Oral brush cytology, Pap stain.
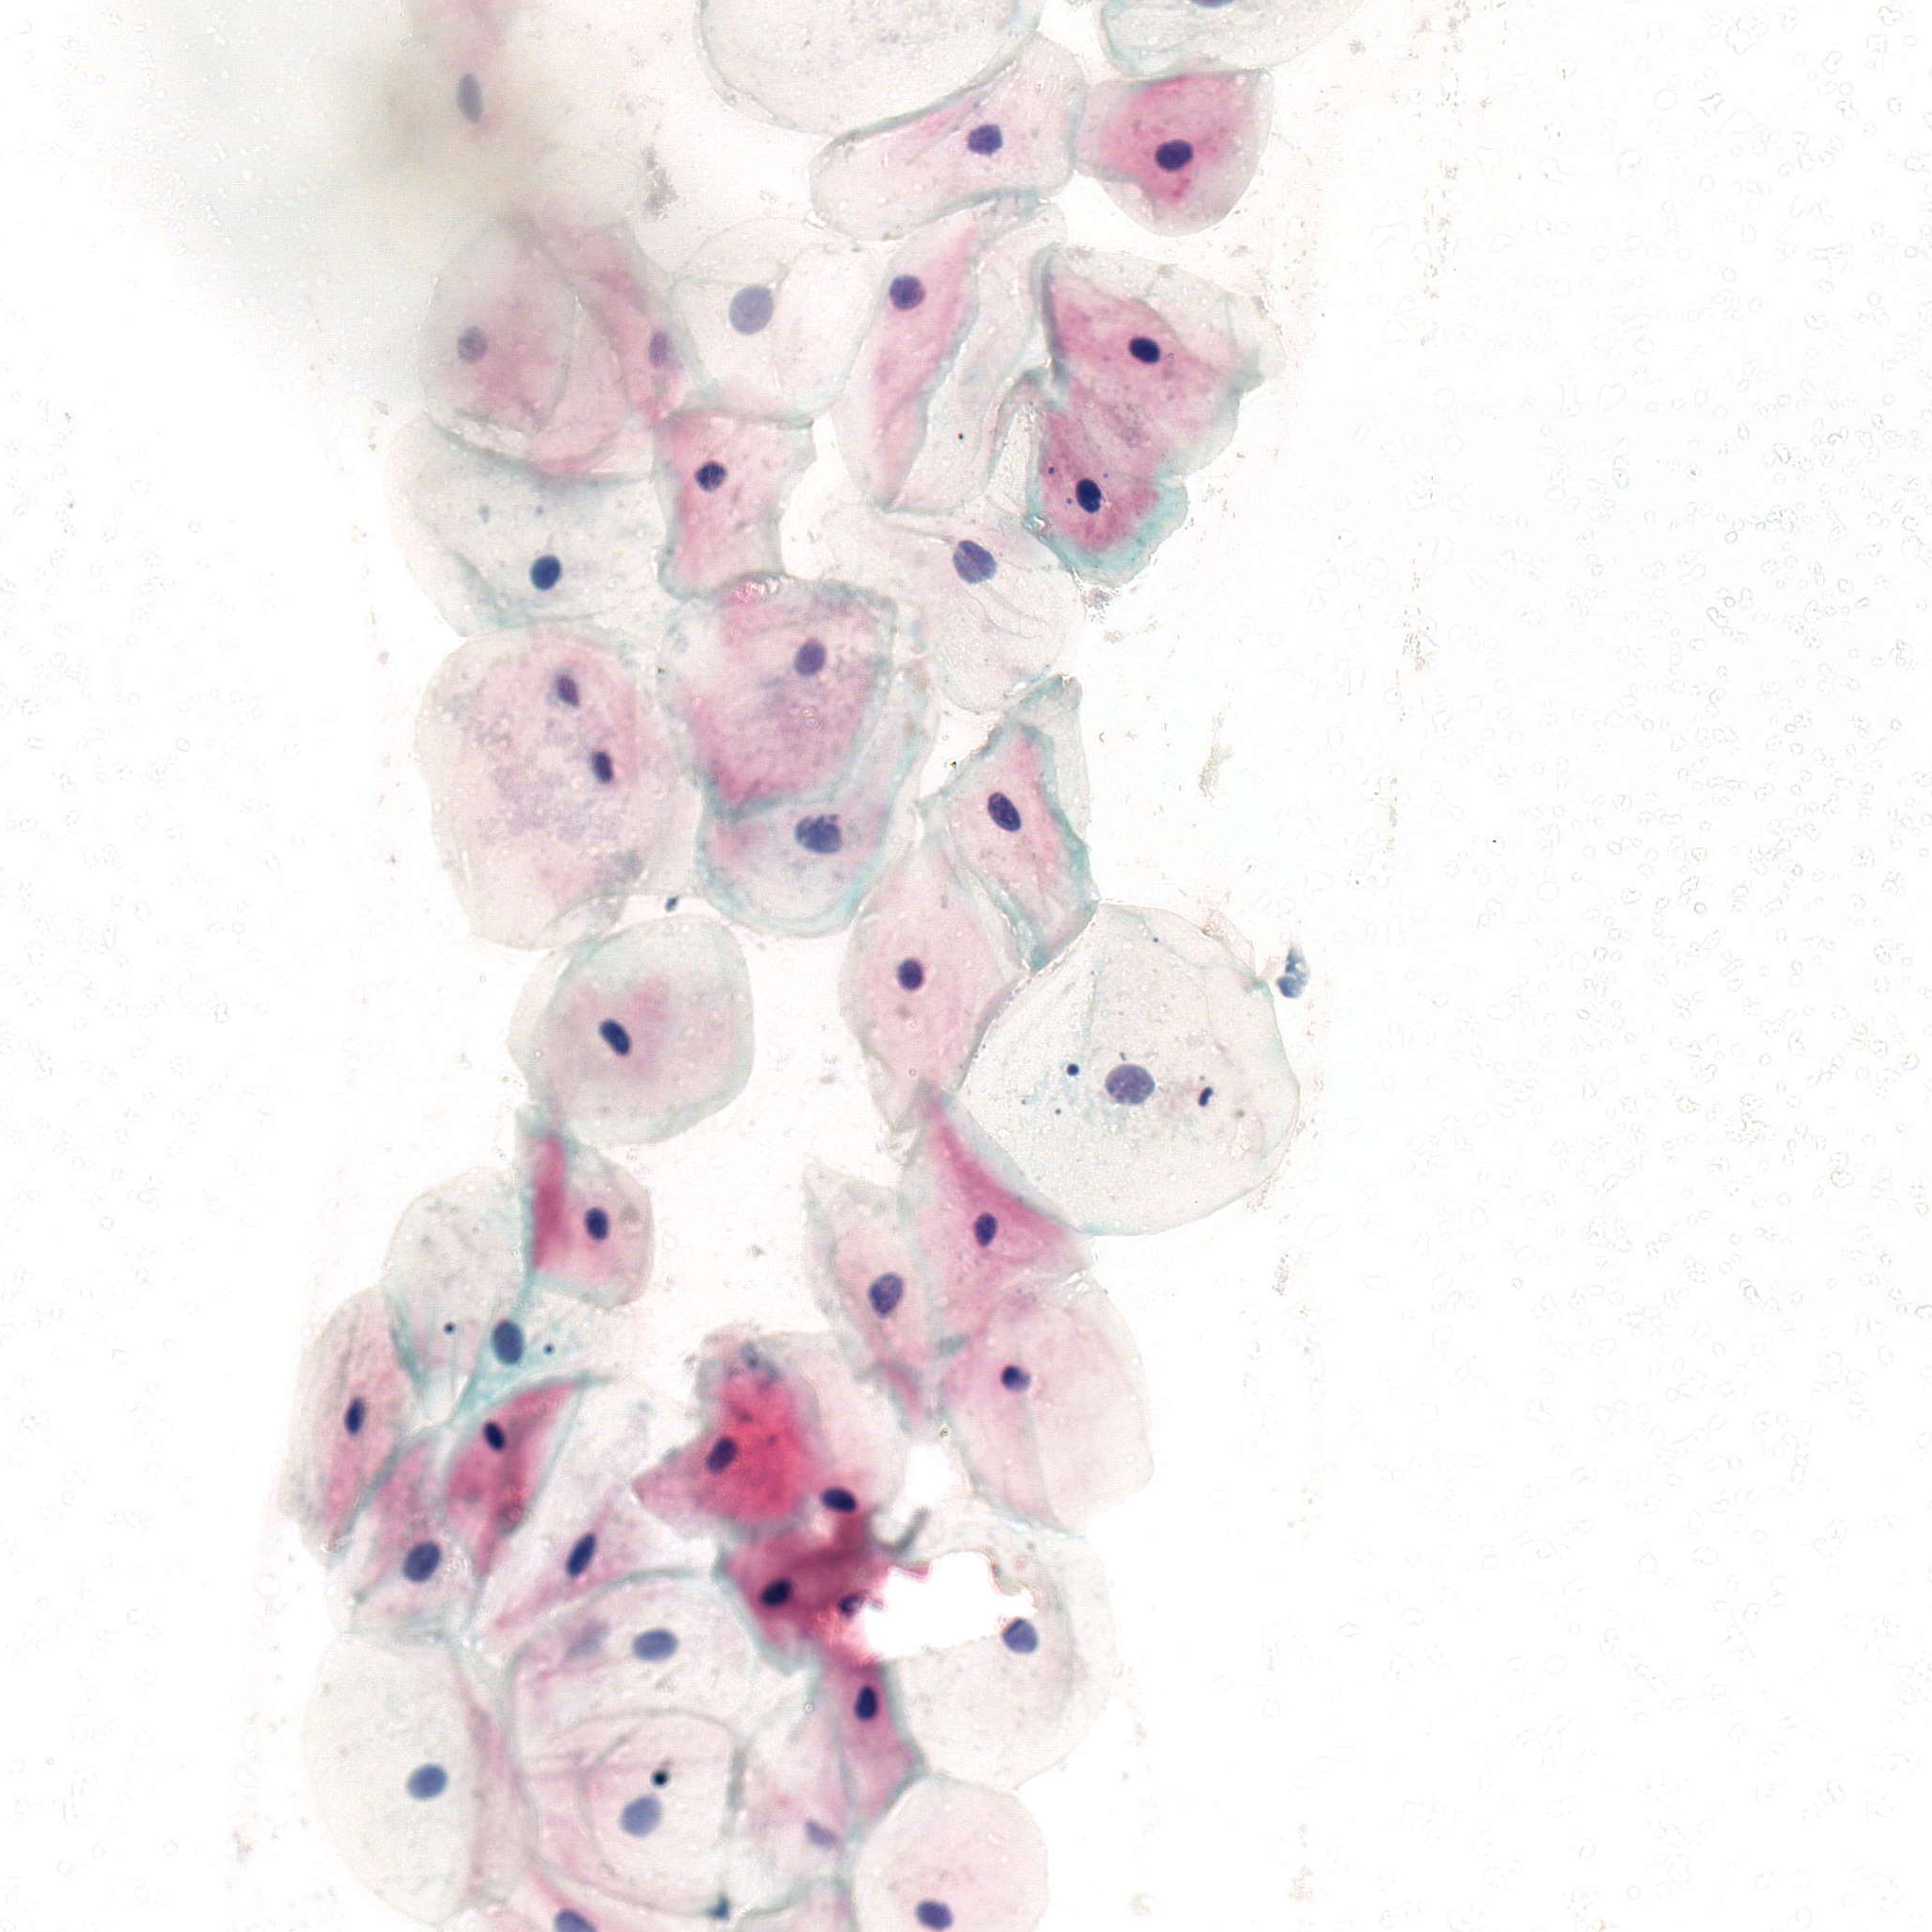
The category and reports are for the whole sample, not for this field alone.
Sample category I (scale I to IV): benign squamous cells without atypia.
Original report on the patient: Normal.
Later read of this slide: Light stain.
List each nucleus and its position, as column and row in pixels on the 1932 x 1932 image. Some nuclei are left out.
Nuclei: column 469, row 98; column 985, row 140; column 1174, row 155; column 906, row 292; column 750, row 308; column 474, row 343; column 1144, row 350; column 709, row 477; column 1089, row 495; column 974, row 562; column 544, row 572; column 808, row 657; column 568, row 691; column 603, row 767; column 1004, row 812; column 817, row 833; column 909, row 974; column 615, row 1036; column 1129, row 1085; column 597, row 1224; column 985, row 1229; column 884, row 1293; column 508, row 1341; column 1016, row 1377; column 353, row 1416; column 494, row 1436; column 721, row 1454; column 839, row 1501; column 582, row 1556; column 421, row 1561; column 778, row 1593; column 1020, row 1636; column 654, row 1644; column 866, row 1703; column 426, row 1782; column 640, row 1814; column 935, row 1914; column 575, row 1921